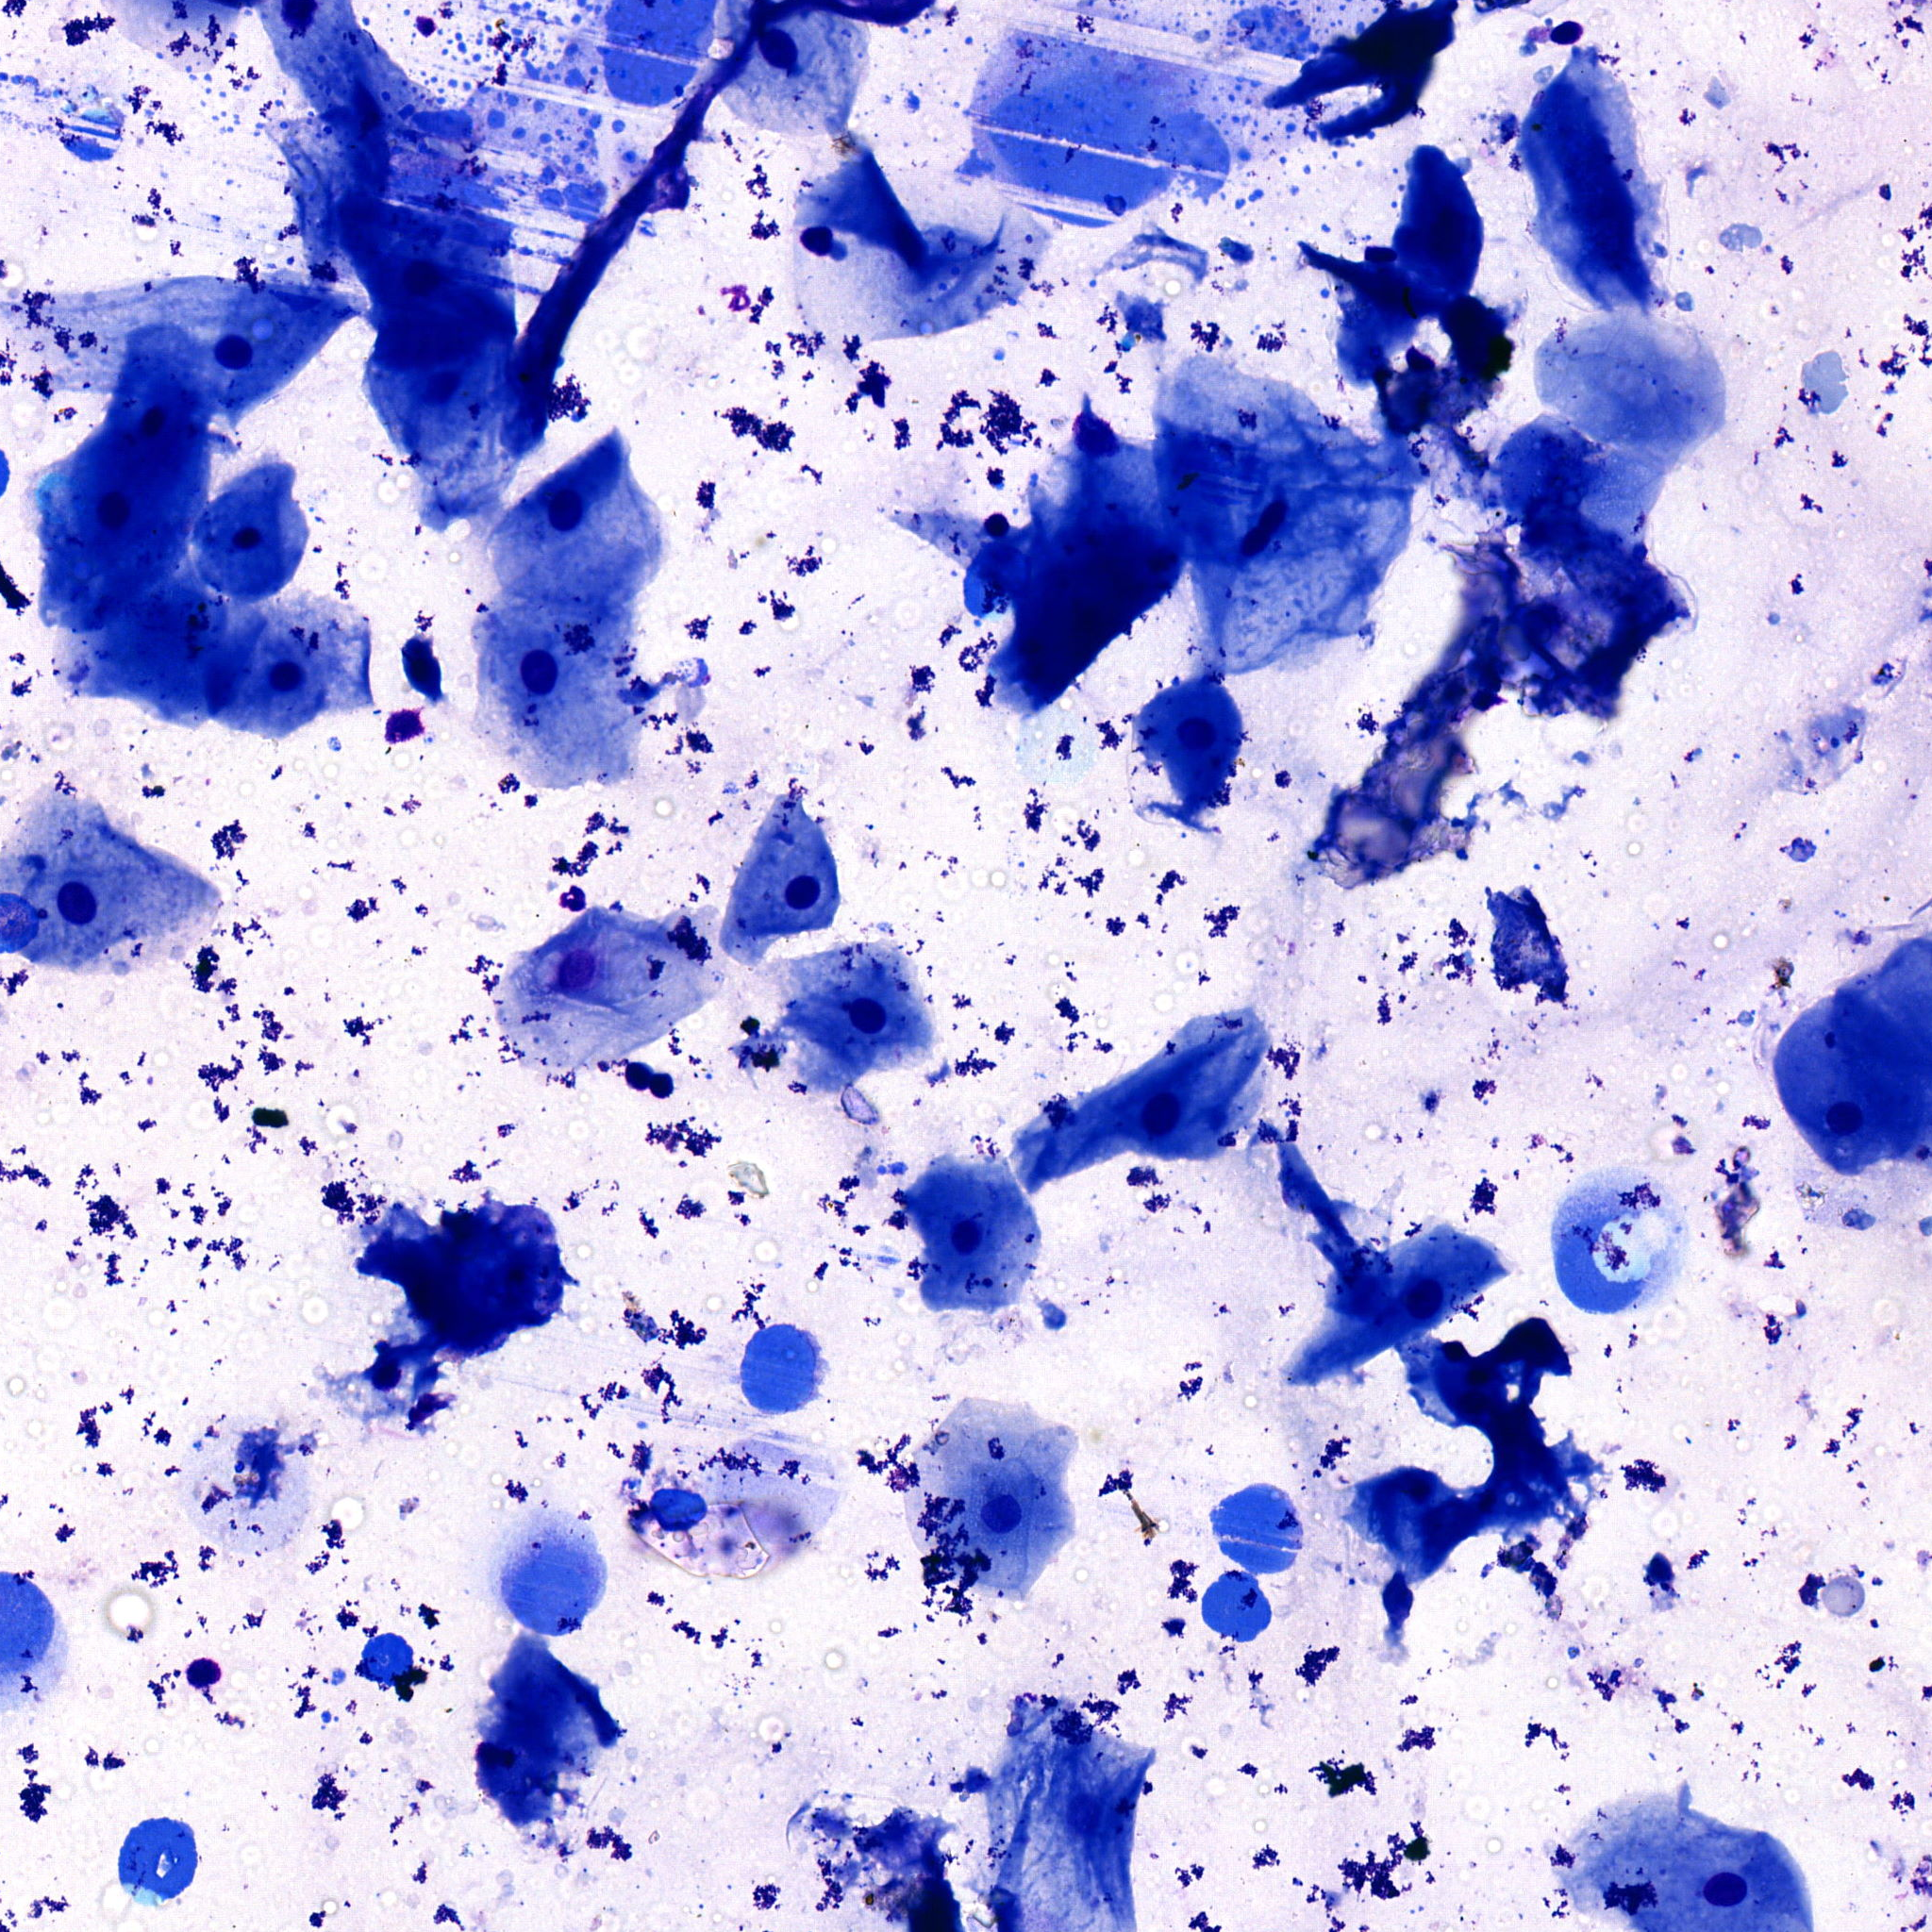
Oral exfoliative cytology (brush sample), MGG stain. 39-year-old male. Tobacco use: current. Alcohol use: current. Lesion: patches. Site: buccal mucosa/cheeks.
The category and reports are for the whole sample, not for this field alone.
The sample was graded category I on a scale from I to IV: normal or benign squamous epithelial cells, no cytological atypia.
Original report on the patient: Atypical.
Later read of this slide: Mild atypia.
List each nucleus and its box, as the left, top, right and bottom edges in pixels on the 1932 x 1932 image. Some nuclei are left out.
Nuclei: left=758, top=28, right=801, bottom=77; left=801, top=227, right=835, bottom=256; left=403, top=260, right=438, bottom=296; left=213, top=334, right=252, bottom=369; left=423, top=368, right=460, bottom=403; left=141, top=407, right=163, bottom=437; left=548, top=489, right=583, bottom=531; left=97, top=491, right=128, bottom=529; left=1241, top=496, right=1289, bottom=556; left=233, top=526, right=261, bottom=549; left=521, top=649, right=558, bottom=697; left=269, top=659, right=304, bottom=691; left=1175, top=717, right=1213, bottom=749; left=785, top=875, right=819, bottom=907; left=57, top=882, right=96, bottom=924; left=558, top=949, right=594, bottom=988; left=842, top=998, right=886, bottom=1033; left=1141, top=1092, right=1180, bottom=1140; left=1825, top=1102, right=1862, bottom=1137; left=951, top=1215, right=985, bottom=1255; left=1407, top=1278, right=1443, bottom=1318; left=980, top=1494, right=1022, bottom=1533; left=1703, top=1872, right=1746, bottom=1906